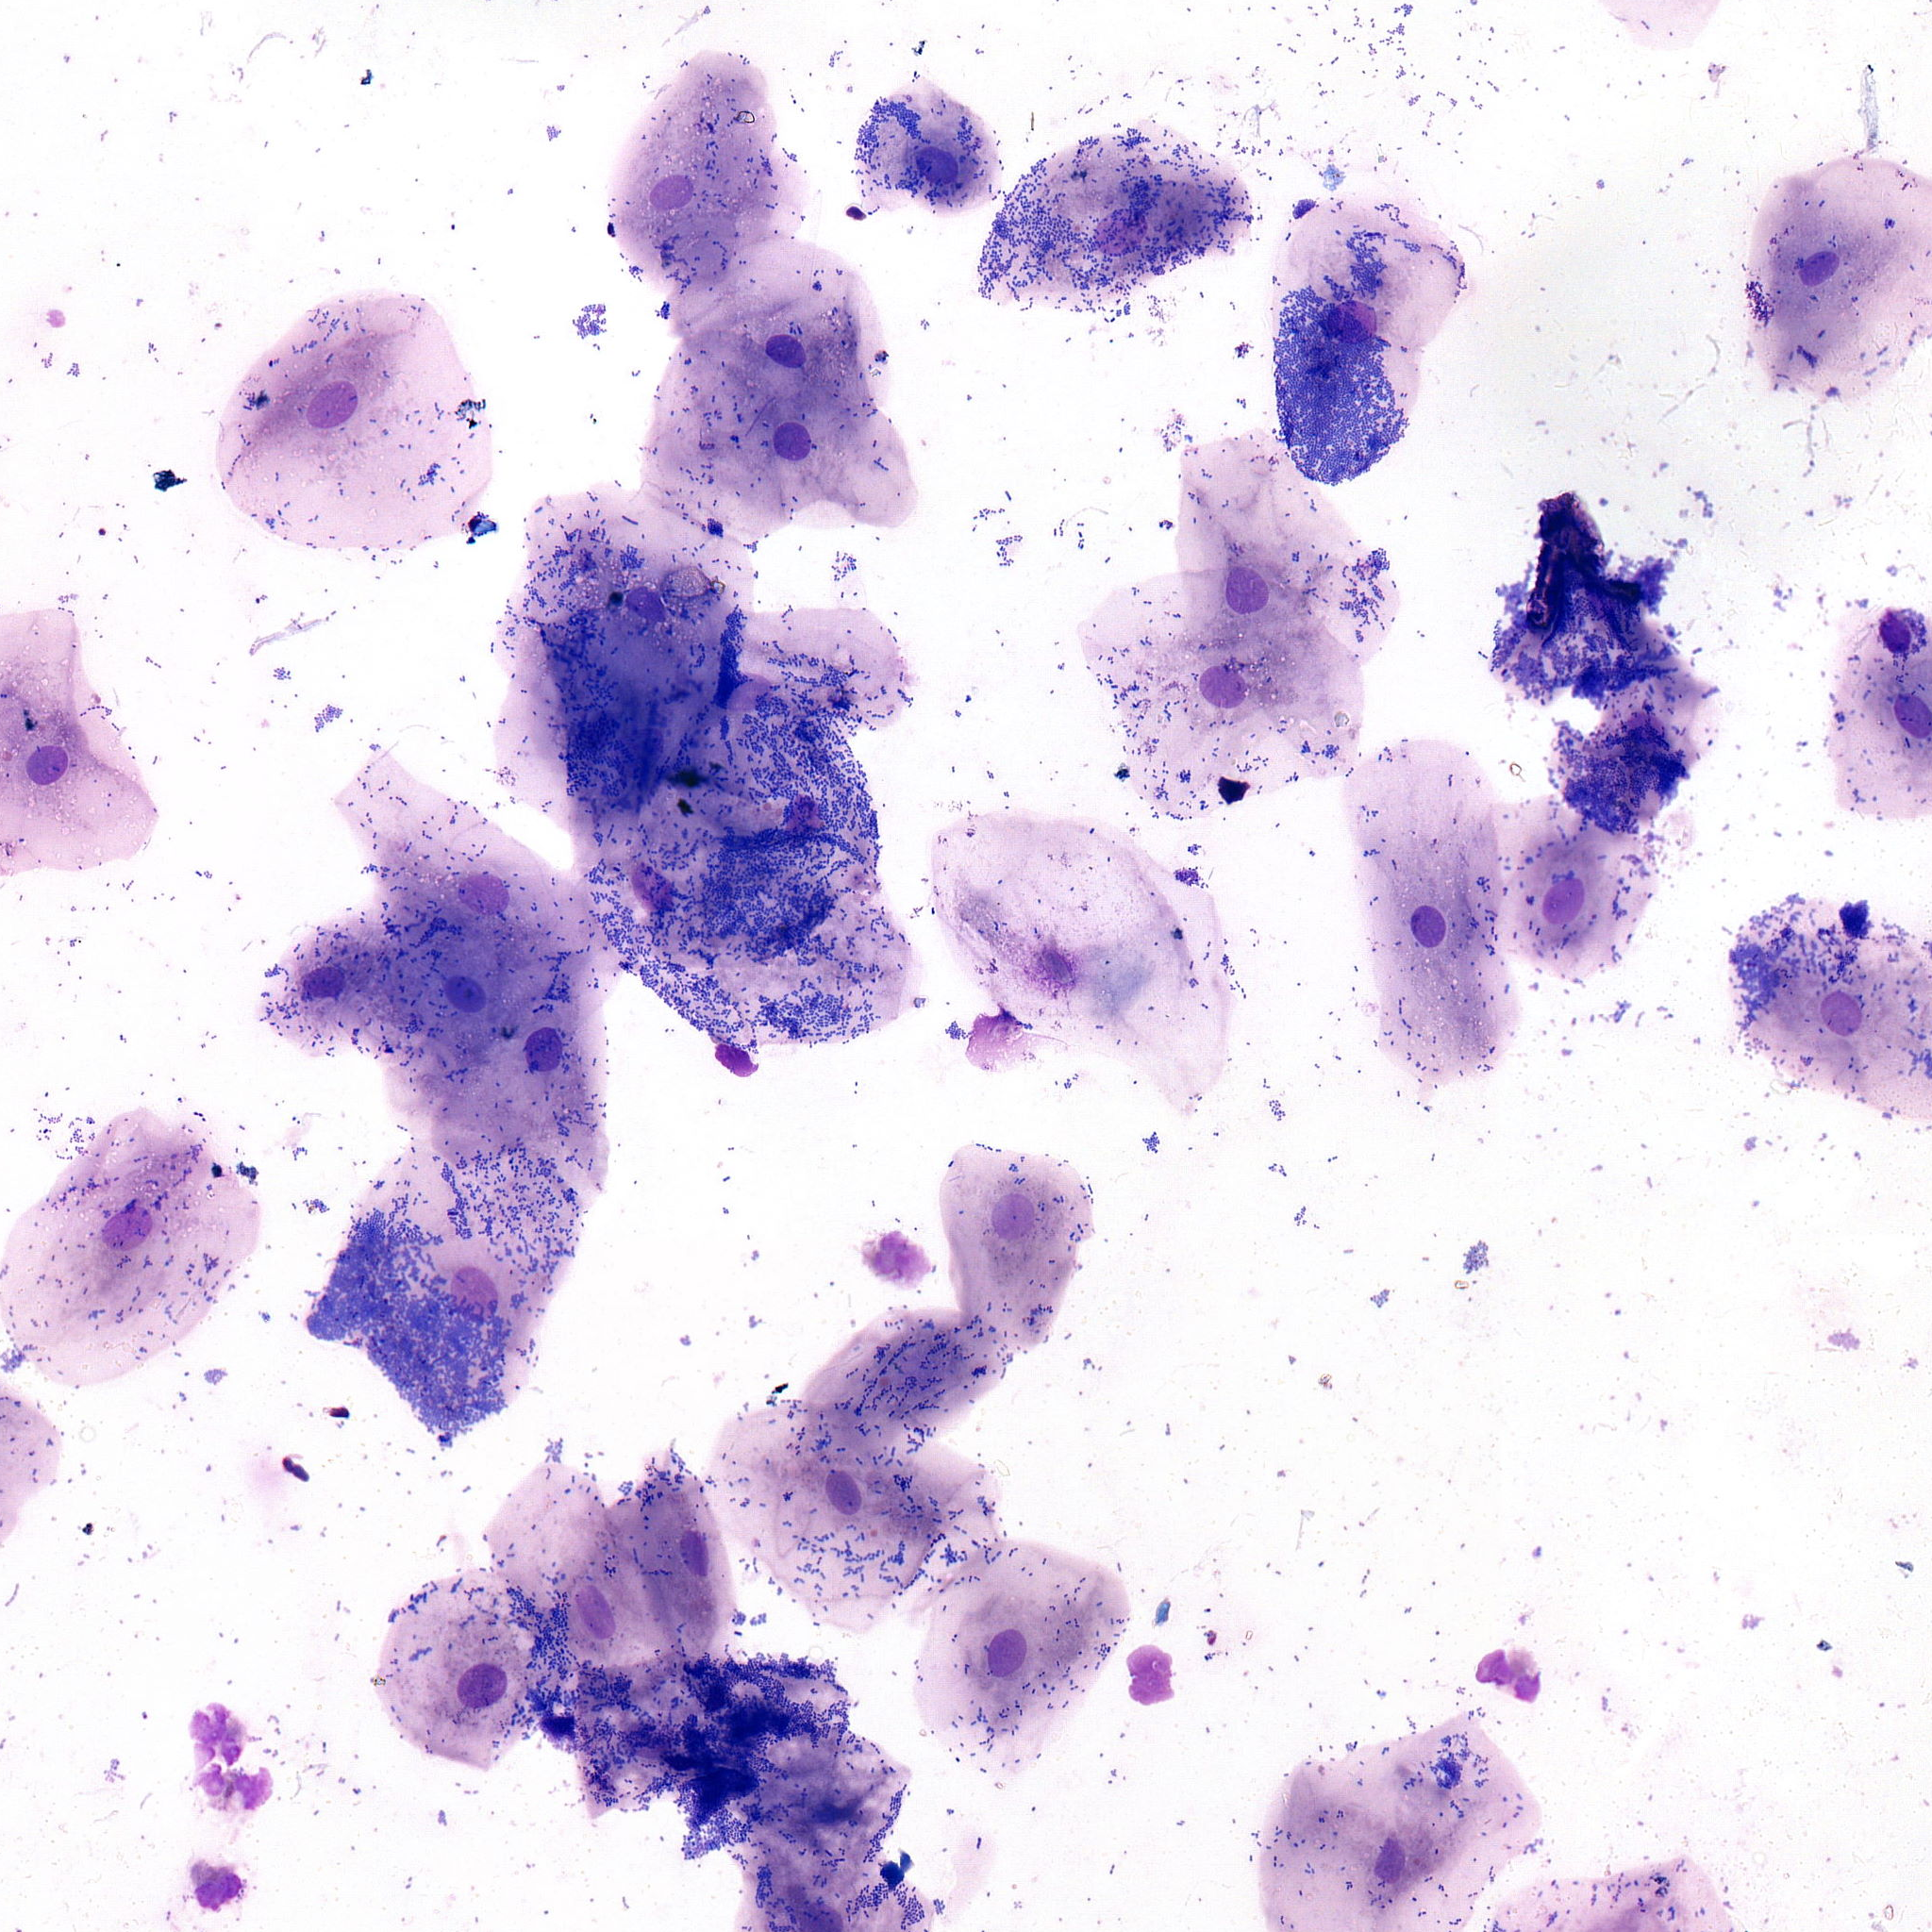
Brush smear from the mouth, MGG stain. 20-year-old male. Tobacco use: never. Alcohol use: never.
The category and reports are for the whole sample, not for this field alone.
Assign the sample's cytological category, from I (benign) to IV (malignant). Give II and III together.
Category I: benign squamous cells without atypia.
First report, for the patient: Normal.
Second report, for this slide: Inflammation.
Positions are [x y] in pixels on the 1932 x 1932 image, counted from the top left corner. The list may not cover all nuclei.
Nuclei: [936 165]; [670 192]; [1119 230]; [1820 268]; [1352 321]; [784 350]; [331 404]; [791 441]; [1246 591]; [644 603]; [1222 687]; [1912 716]; [46 764]; [807 814]; [652 889]; [483 893]; [1562 901]; [1427 925]; [324 983]; [464 993]; [1840 1013]; [542 1049]; [1013 1216]; [126 1223]; [474 1292]; [843 1491]; [692 1552]; [595 1612]; [1007 1653]; [482 1685]; [1390 1860]